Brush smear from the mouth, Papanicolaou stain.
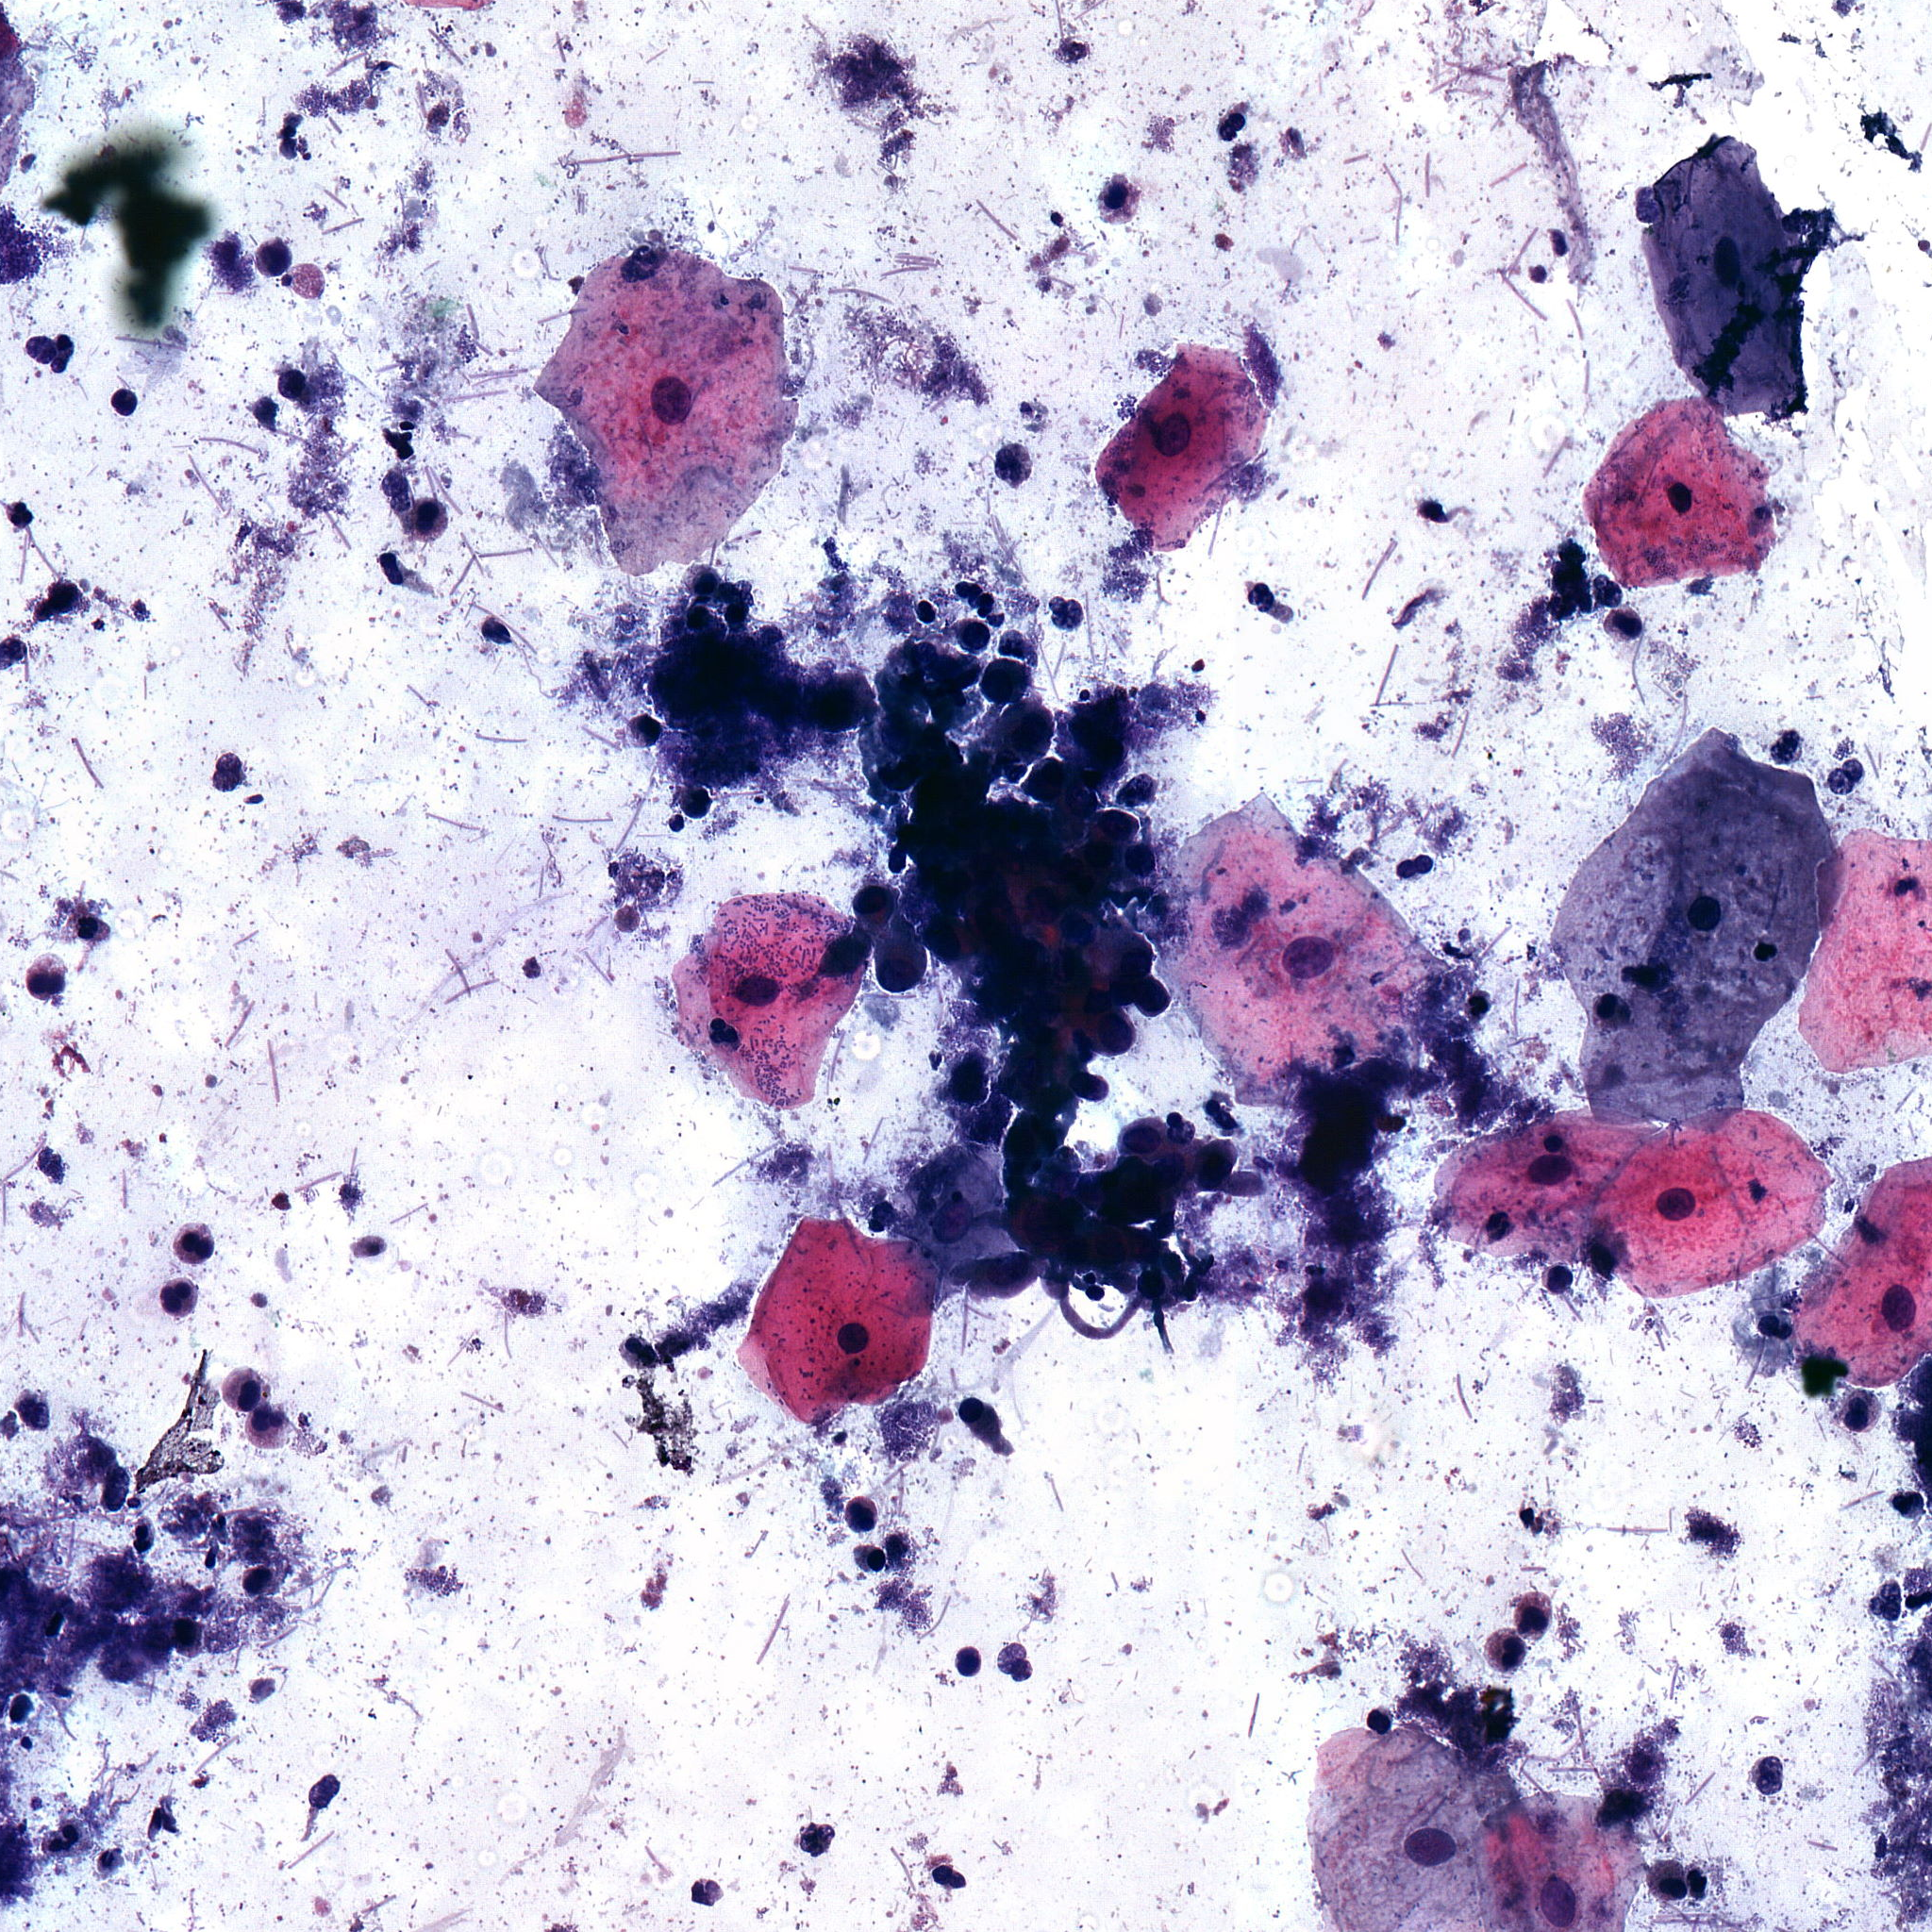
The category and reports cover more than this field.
Sample category I (scale I to IV): benign squamous cells without atypia.
Patient's initial cytology report: Normal.
Review of this slide: NILM.
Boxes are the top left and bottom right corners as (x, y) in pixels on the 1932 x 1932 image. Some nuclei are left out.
Nuclei: (1716, 237), (1740, 287); (652, 376), (691, 424); (1155, 413), (1190, 457); (1667, 483), (1690, 513); (1687, 896), (1722, 930); (1210, 909), (1247, 952); (817, 934), (868, 976); (1282, 938), (1332, 979); (737, 974), (783, 1006); (1528, 1156), (1572, 1186); (1655, 1188), (1696, 1221); (1882, 1285), (1915, 1330); (839, 1323), (868, 1355); (1406, 1829), (1456, 1865); (1540, 1879), (1574, 1927)